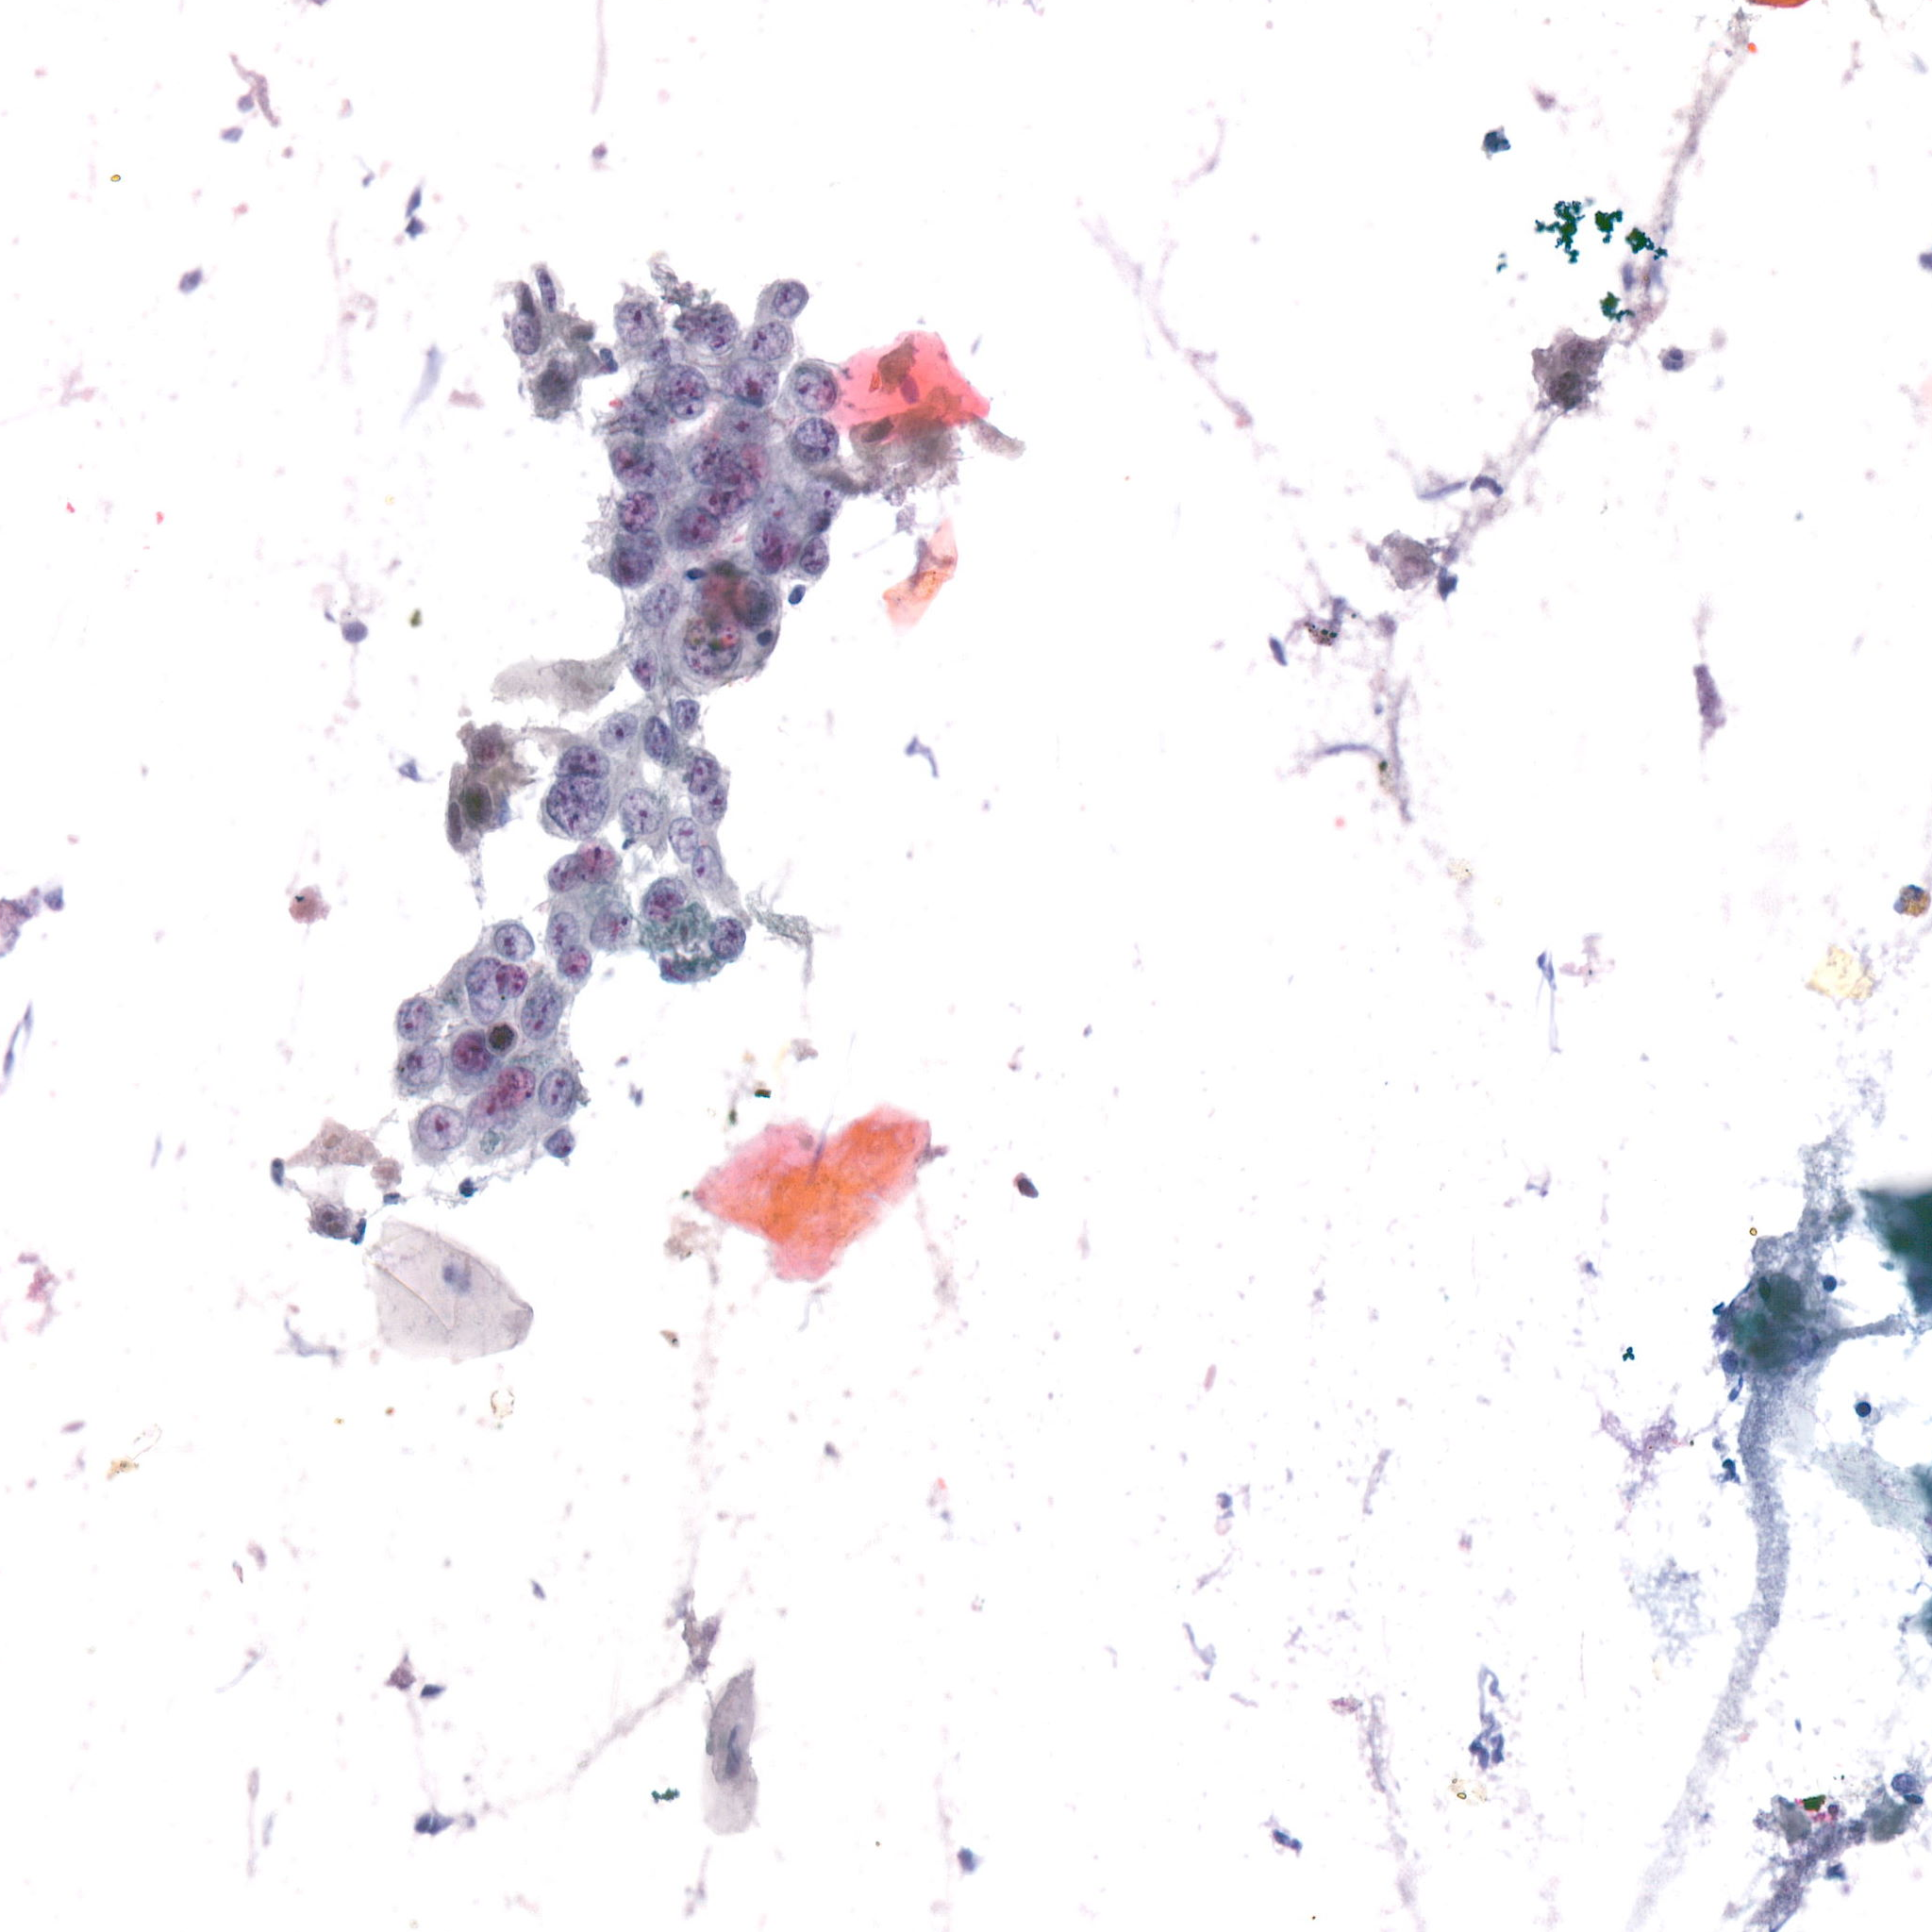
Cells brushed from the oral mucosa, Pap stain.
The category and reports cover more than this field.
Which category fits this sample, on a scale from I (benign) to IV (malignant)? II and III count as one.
Category IV: malignant cells with marked atypia.
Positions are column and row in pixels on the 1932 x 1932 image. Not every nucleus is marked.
Nuclei: column 791, row 299; column 634, row 324; column 706, row 327; column 526, row 333; column 772, row 339; column 754, row 382; column 816, row 387; column 685, row 392; column 816, row 441; column 709, row 462; column 630, row 466; column 735, row 487; column 825, row 505; column 638, row 514; column 693, row 528; column 632, row 568; column 660, row 603; column 712, row 647; column 643, row 674; column 687, row 716; column 619, row 731; column 658, row 741; column 584, row 761; column 704, row 777; column 709, row 805; column 576, row 808; column 641, row 811; column 683, row 841; column 601, row 862; column 708, row 868; column 566, row 872; column 664, row 901; column 621, row 920; column 562, row 934; column 728, row 940; column 516, row 943; column 573, row 965; column 513, row 982; column 484, row 990; column 541, row 1012; column 415, row 1017; column 471, row 1053; column 419, row 1066; column 518, row 1087; column 557, row 1092; column 493, row 1109; column 441, row 1127; column 733, row 1762
First report, for the patient: Squamous cell carcinoma.
Second report, for this slide: Malignant cells are present; SCC.